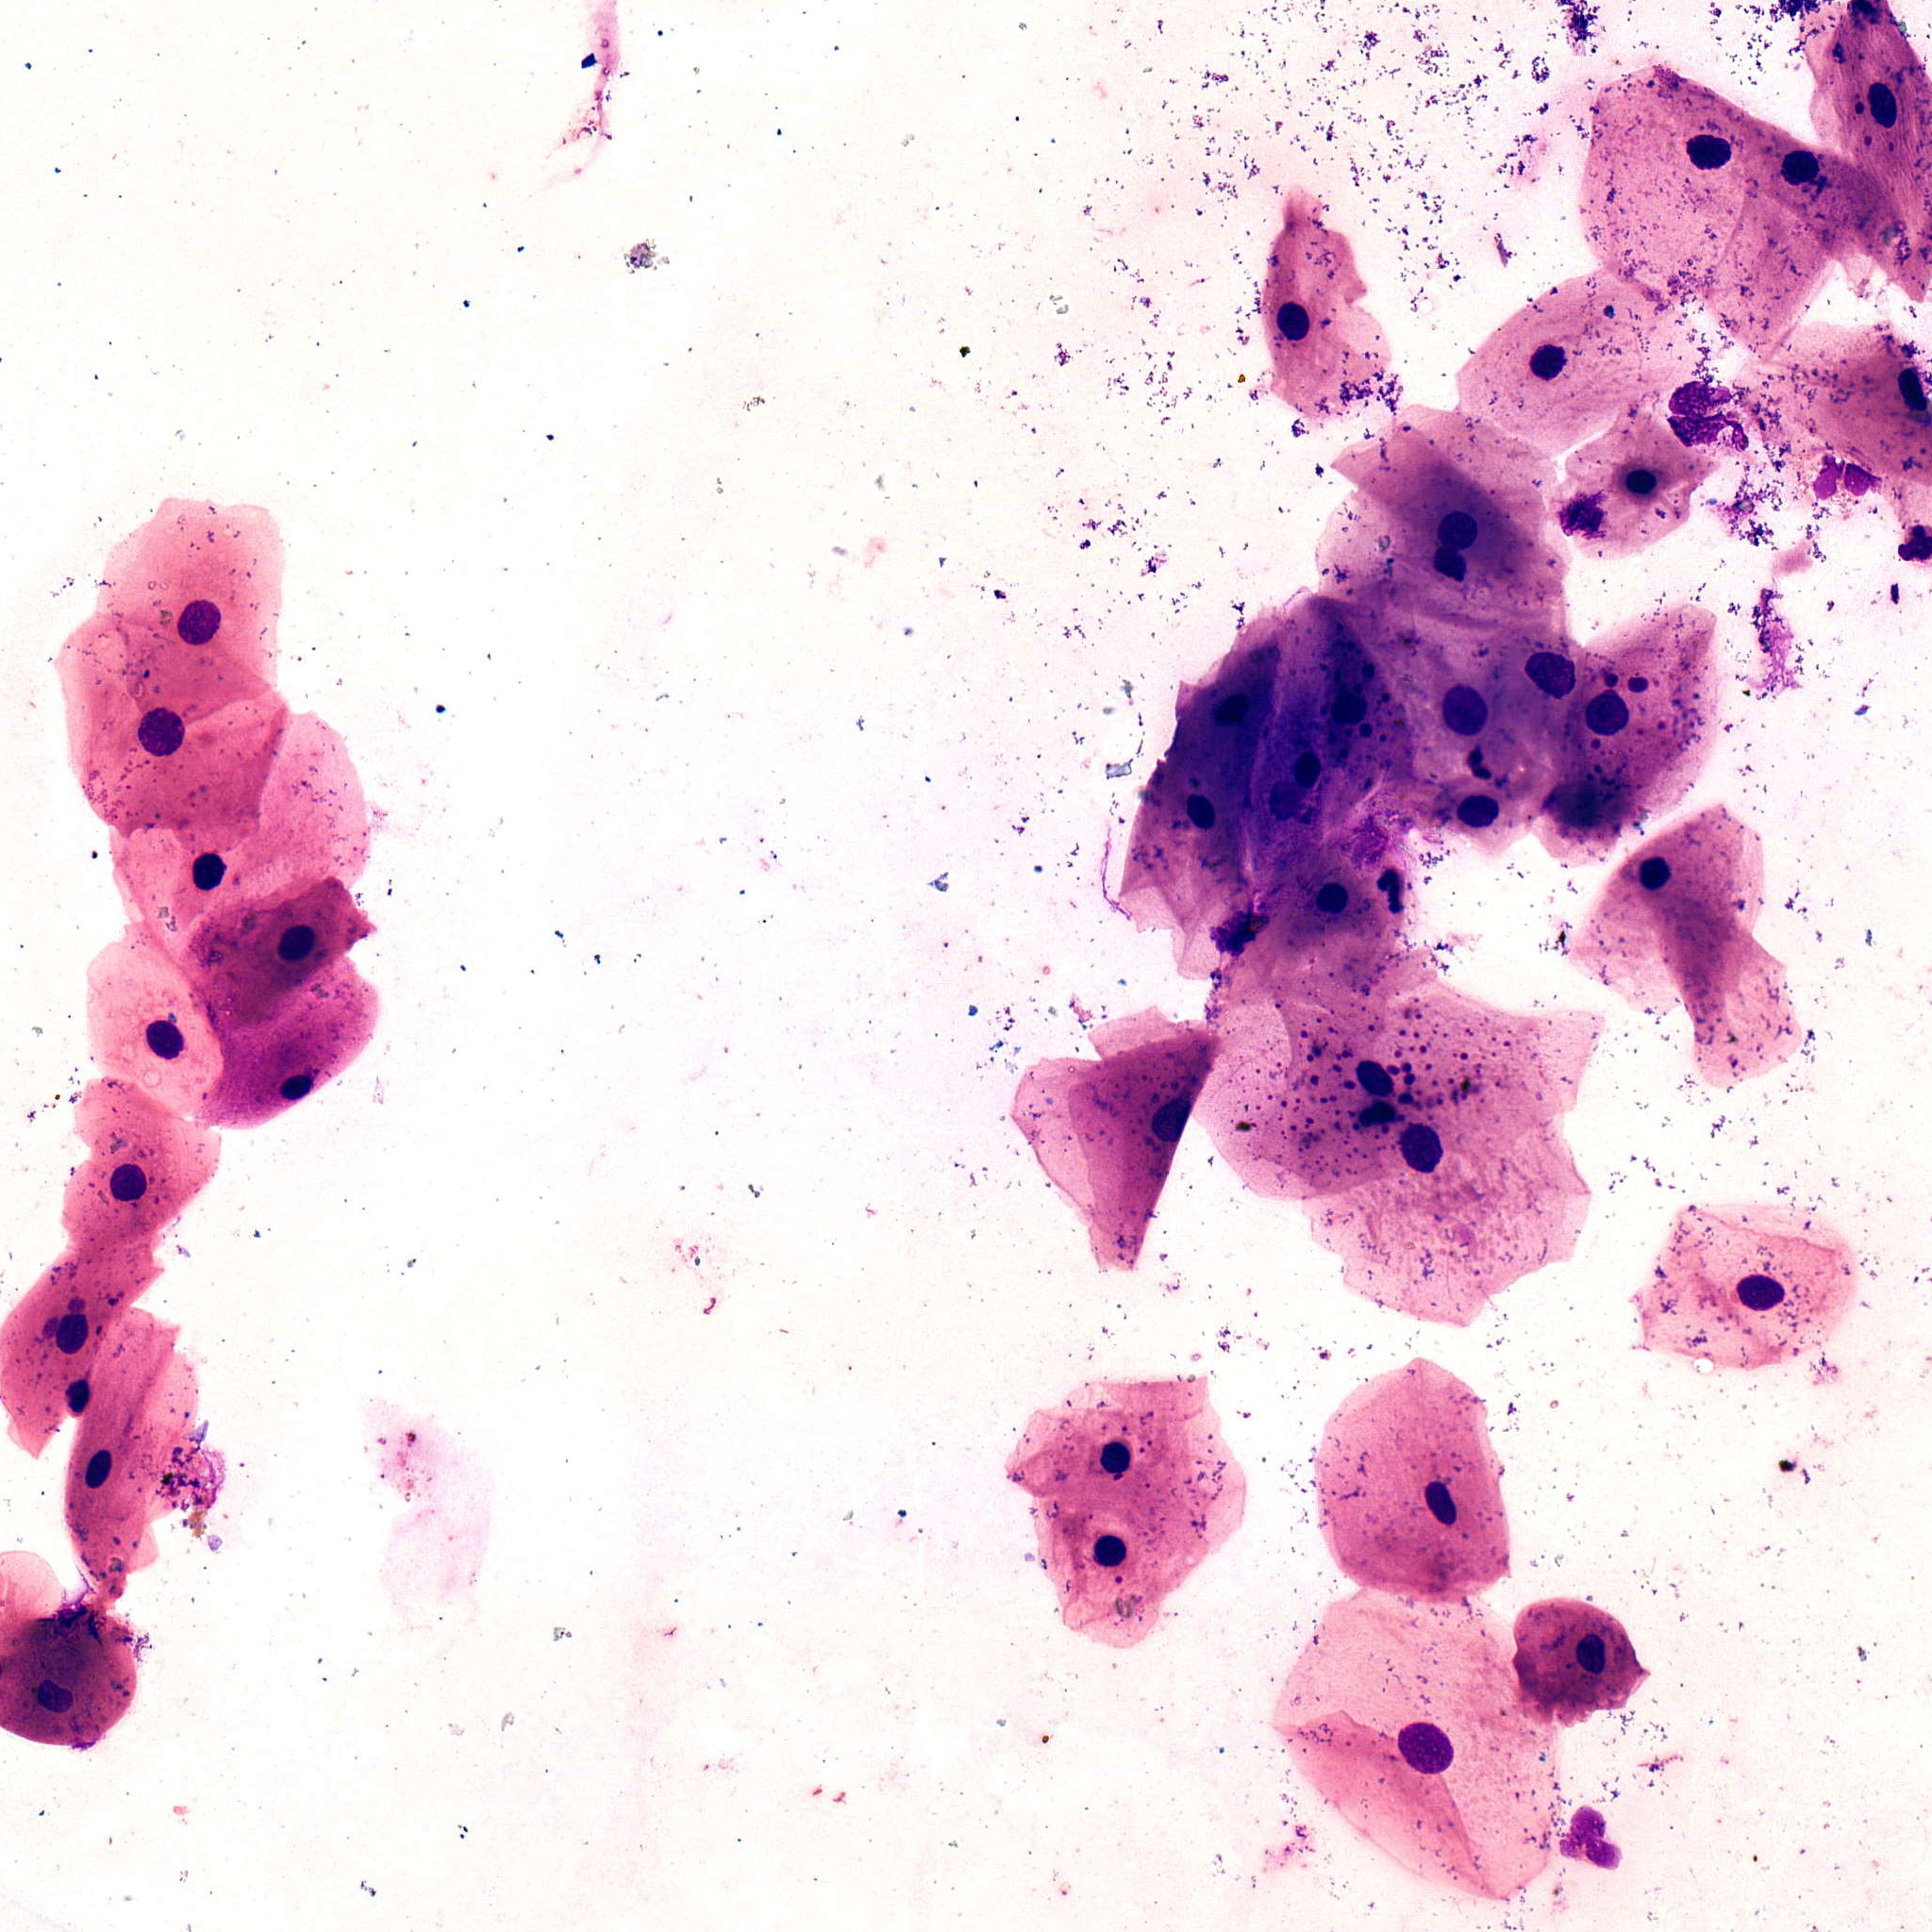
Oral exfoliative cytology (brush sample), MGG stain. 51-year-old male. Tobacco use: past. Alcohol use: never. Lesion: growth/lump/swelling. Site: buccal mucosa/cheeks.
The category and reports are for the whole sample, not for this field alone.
Sample category I (scale I to IV): normal or benign squamous epithelial cells, no cytological atypia.
Original report on the patient: Normal.
Later read of this slide: Normal.
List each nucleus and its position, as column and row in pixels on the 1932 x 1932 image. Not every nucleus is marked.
Nuclei: column 1882, row 105; column 1707, row 151; column 1801, row 167; column 1292, row 321; column 1548, row 362; column 1913, row 390; column 1640, row 482; column 1457, row 530; column 199, row 622; column 1549, row 675; column 1232, row 708; column 1350, row 708; column 1465, row 709; column 1607, row 712; column 161, row 731; column 1307, row 771; column 1286, row 800; column 1477, row 811; column 1200, row 811; column 209, row 871; column 1655, row 873; column 1332, row 898; column 295, row 942; column 164, row 1039; column 1374, row 1079; column 297, row 1086; column 1171, row 1119; column 1421, row 1148; column 128, row 1183; column 1760, row 1291; column 72, row 1333; column 1115, row 1461; column 99, row 1469; column 1441, row 1503; column 1110, row 1550; column 1590, row 1654; column 55, row 1697; column 1425, row 1748